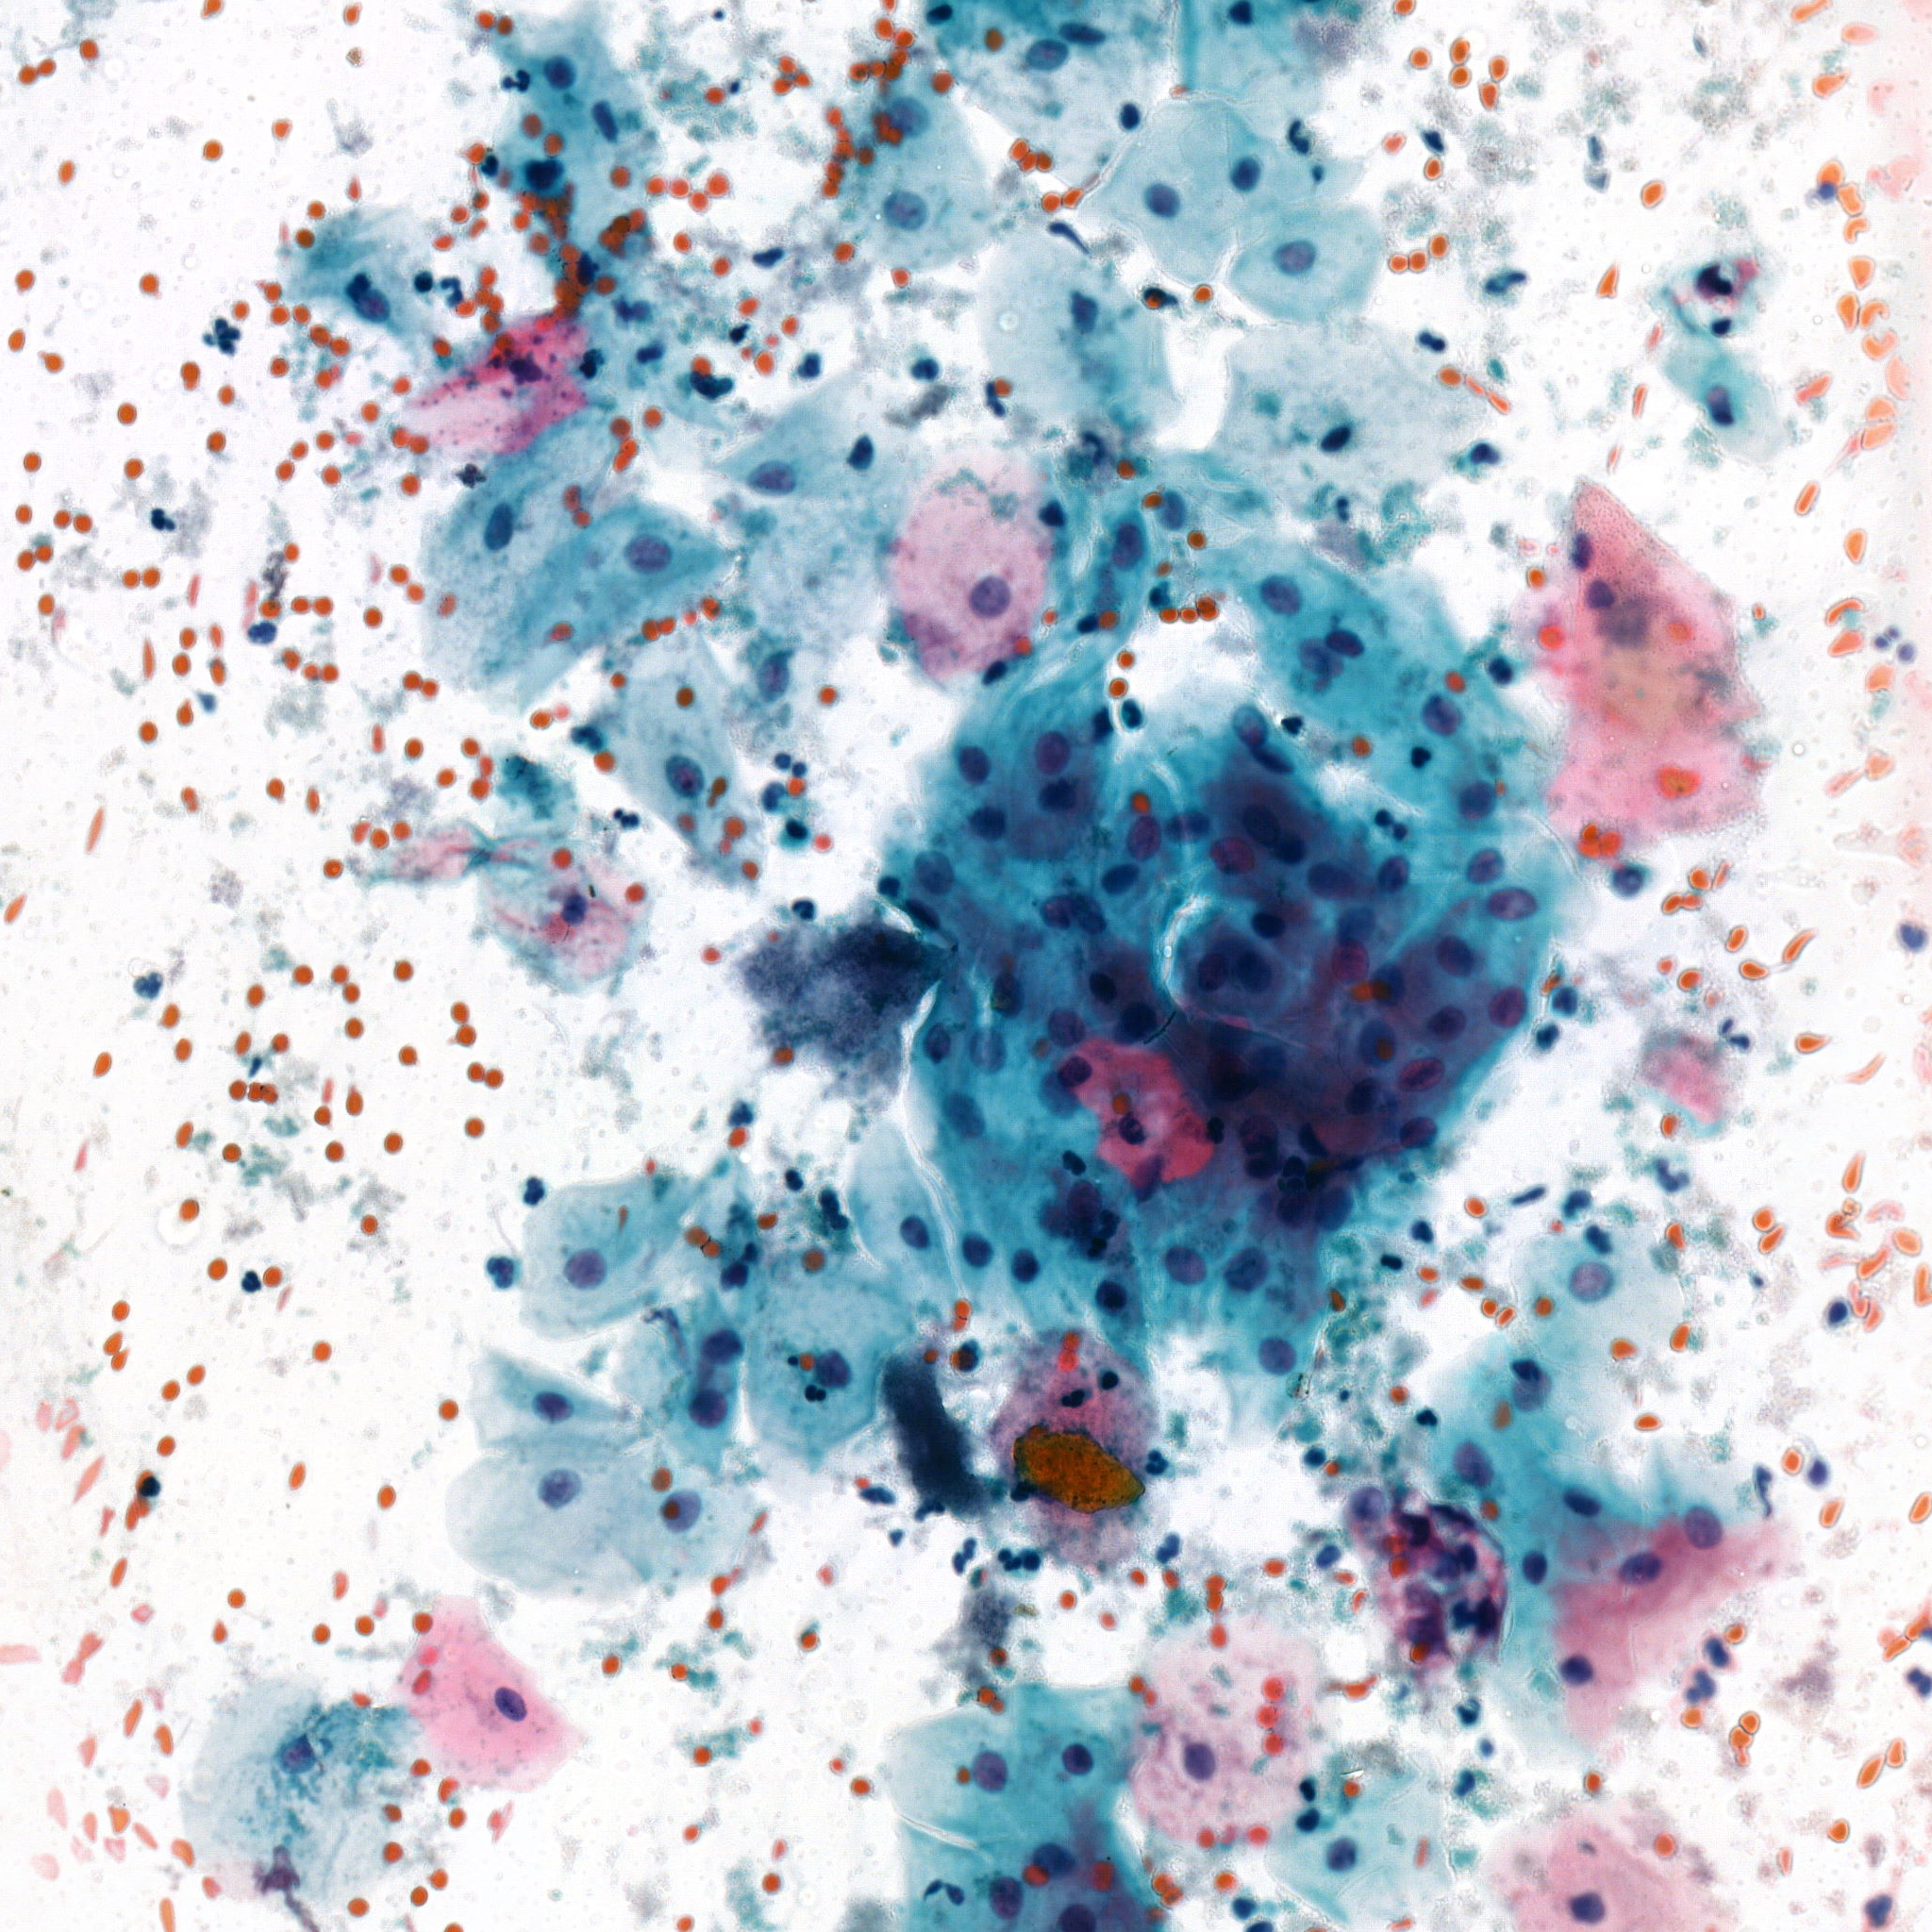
Oral brush cytology, Pap stain.
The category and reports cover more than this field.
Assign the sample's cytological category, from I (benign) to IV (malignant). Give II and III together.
Category II or III: mild changes up to atypical or suspicious cells, not definitely malignant.
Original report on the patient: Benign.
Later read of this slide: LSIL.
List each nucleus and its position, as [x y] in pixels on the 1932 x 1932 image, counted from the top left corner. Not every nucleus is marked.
Nuclei: [1082 33]; [1045 55]; [558 72]; [604 120]; [1245 174]; [543 176]; [1161 200]; [904 210]; [1294 257]; [371 304]; [1083 311]; [1721 406]; [1335 439]; [859 452]; [770 478]; [1174 511]; [499 526]; [1129 548]; [648 554]; [1600 594]; [990 595]; [1280 595]; [1321 658]; [1440 716]; [1250 728]; [1052 751]; [973 765]; [685 777]; [1057 794]; [1477 800]; [986 822]; [1262 824]; [1187 826]; [1142 836]; [1289 847]; [1232 855]; [1484 866]; [933 873]; [1392 874]; [1120 878]; [1332 880]; [1511 904]; [1056 912]; [1089 914]; [1267 924]; [1456 956]; [1350 963]; [1252 969]; [1211 971]; [1389 983]; [1101 987]; [1506 1007]; [1140 1021]; [1446 1022]; [1066 1028]; [937 1041]; [987 1048]; [1233 1072]; [1058 1096]; [1362 1096]; [963 1114]; [1417 1132]; [1257 1135]; [1311 1139]; [1148 1178]; [1084 1203]; [914 1232]; [976 1251]; [1184 1264]; [1024 1265]; [584 1268]; [1245 1269]; [1590 1282]; [1111 1295]; [722 1346]; [1276 1354]; [831 1369]; [1532 1394]; [708 1403]; [553 1407]; [1472 1465]; [559 1488]; [1581 1502]; [1702 1527]; [1640 1566]; [1533 1567]; [1575 1670]; [510 1704]; [1076 1759]; [1199 1761]; [989 1771]; [1341 1854]; [1052 1859]; [1005 1898]; [1586 1907]; [1075 1917]